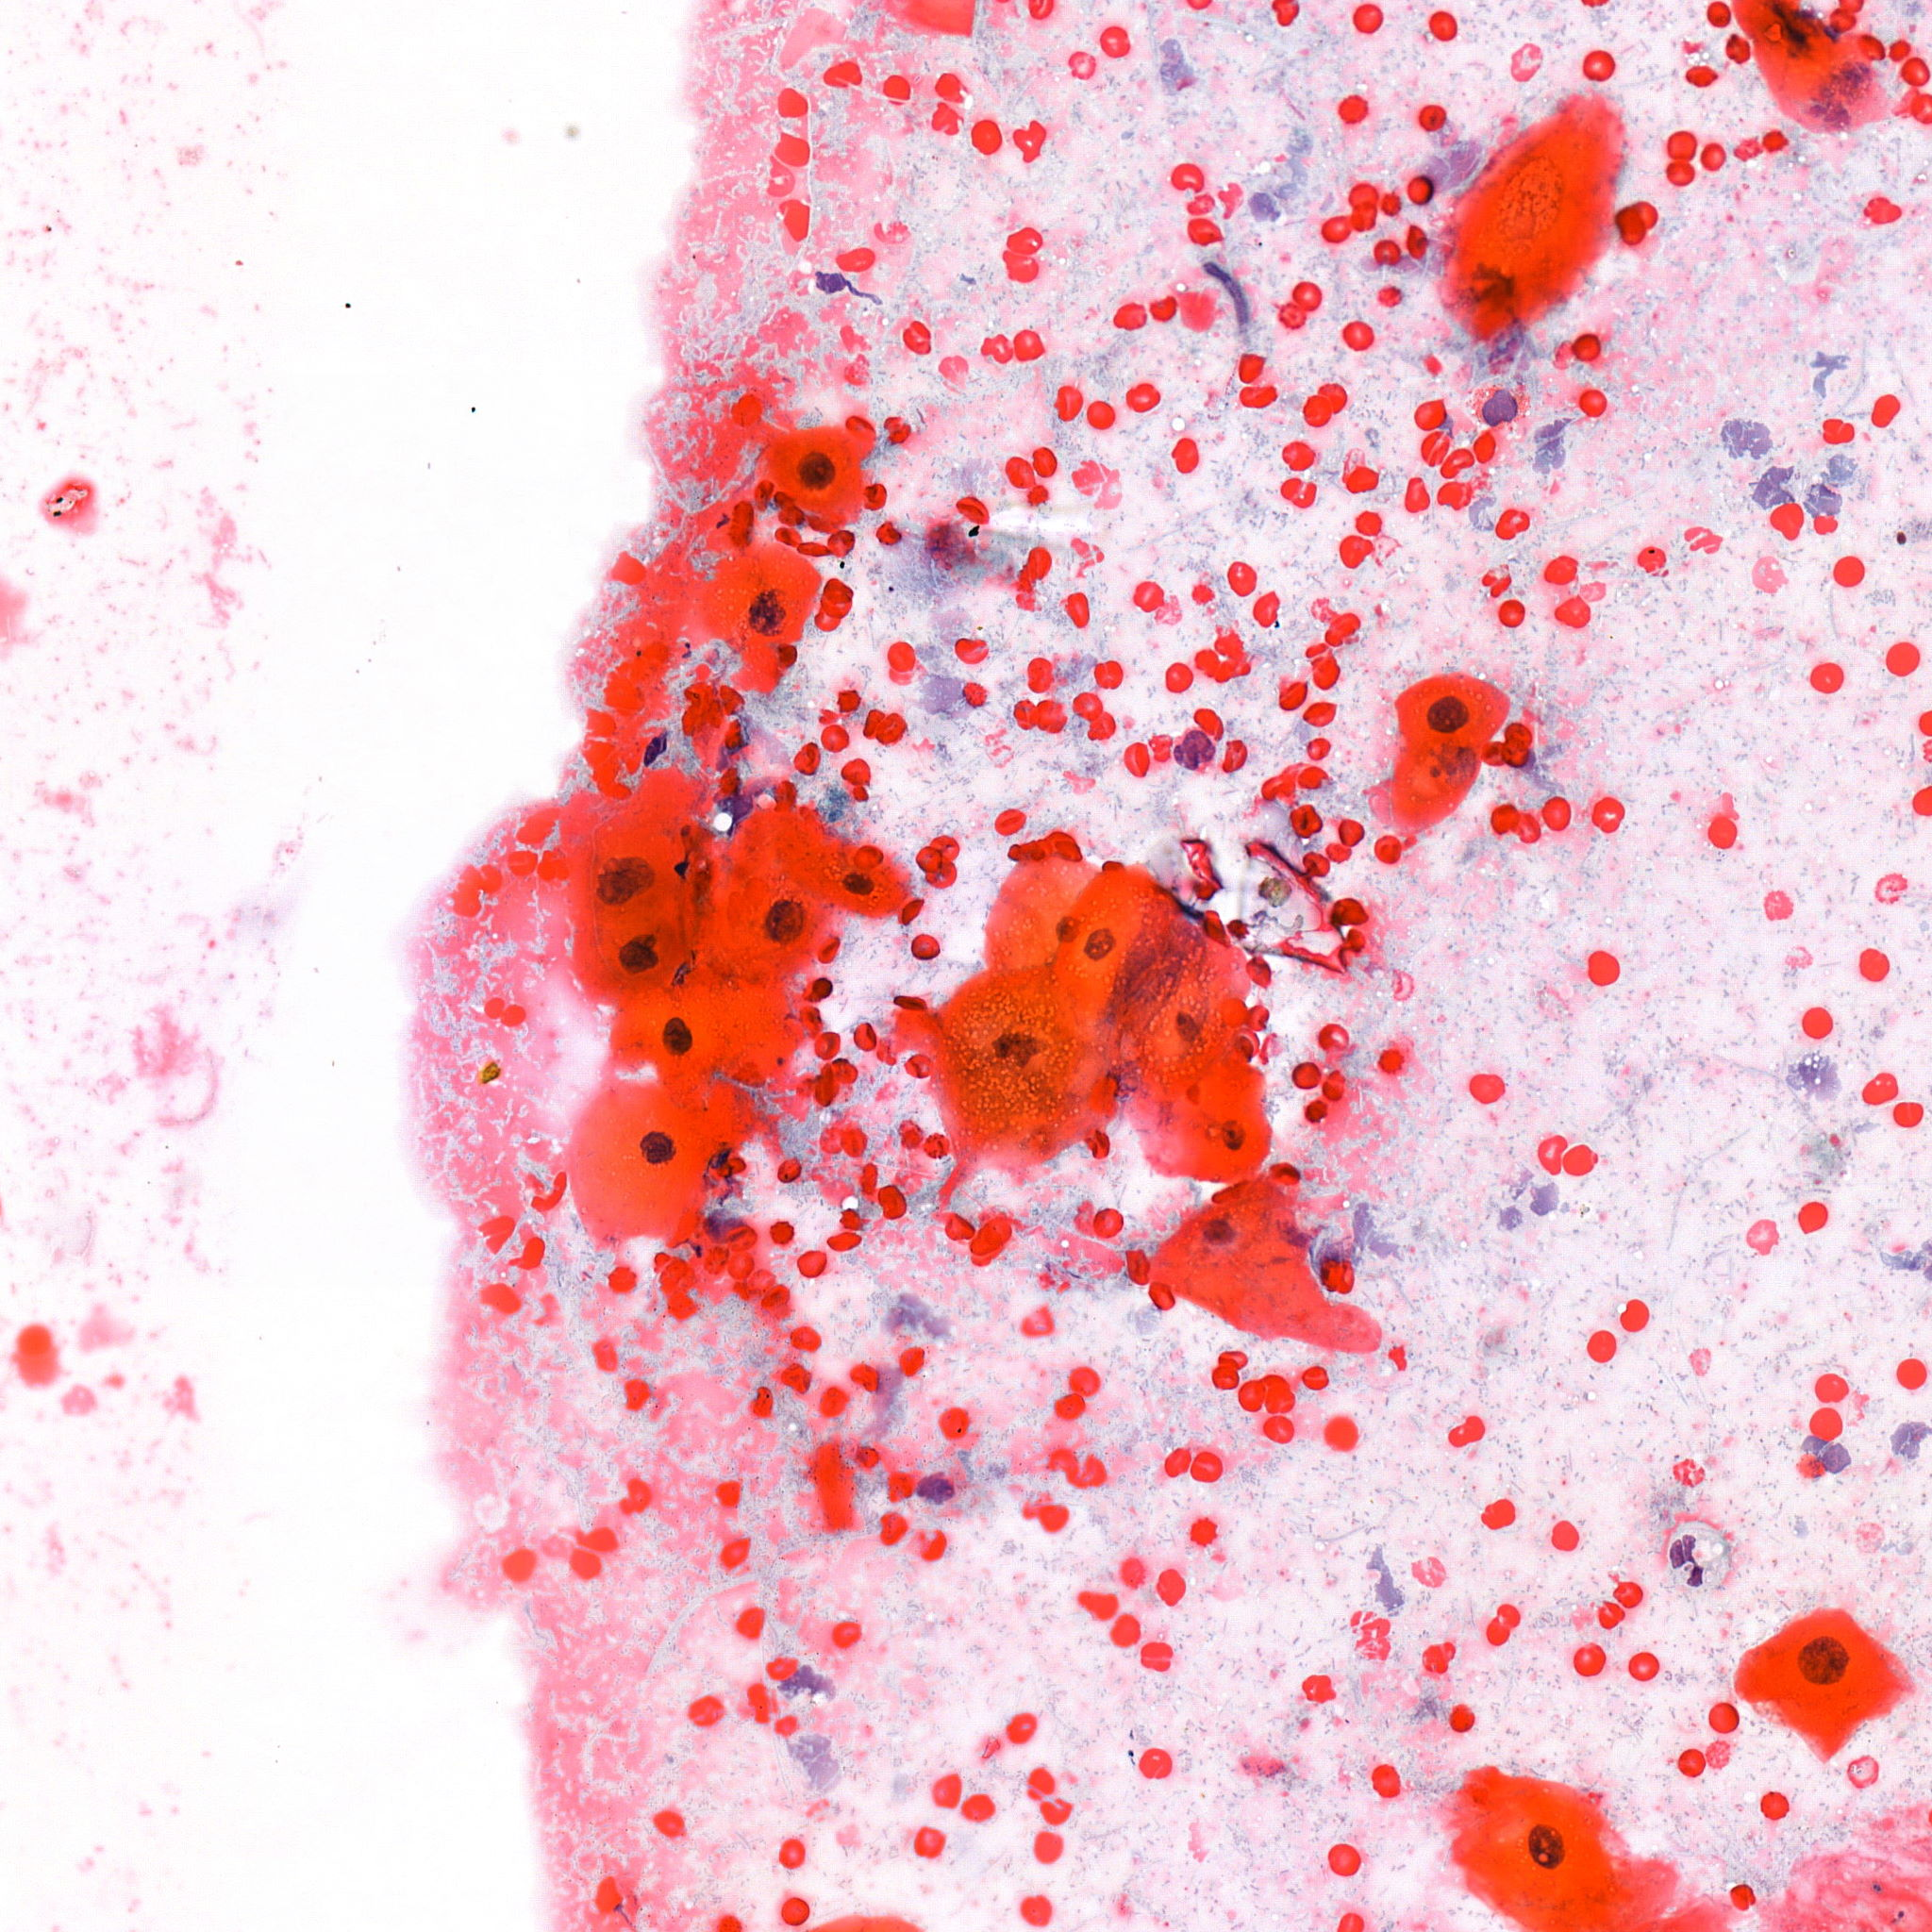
Oral brush cytology, Papanicolaou stain.
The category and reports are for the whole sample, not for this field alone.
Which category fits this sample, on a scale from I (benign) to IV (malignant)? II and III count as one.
Category IV: malignant cells with marked atypia.
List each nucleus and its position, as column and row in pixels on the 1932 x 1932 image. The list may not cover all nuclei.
Nuclei: column 1774, row 33; column 1499, row 407; column 816, row 470; column 741, row 525; column 767, row 612; column 1448, row 715; column 868, row 858; column 625, row 881; column 858, row 883; column 784, row 922; column 1067, row 929; column 1099, row 944; column 638, row 954; column 1186, row 1027; column 677, row 1036; column 1019, row 1049; column 1234, row 1135; column 657, row 1148; column 1219, row 1230; column 1824, row 1660; column 1546, row 1847
Original report on the patient: Squamous cell carcinoma.
Later read of this slide: Cell quantity adequate, SCC.